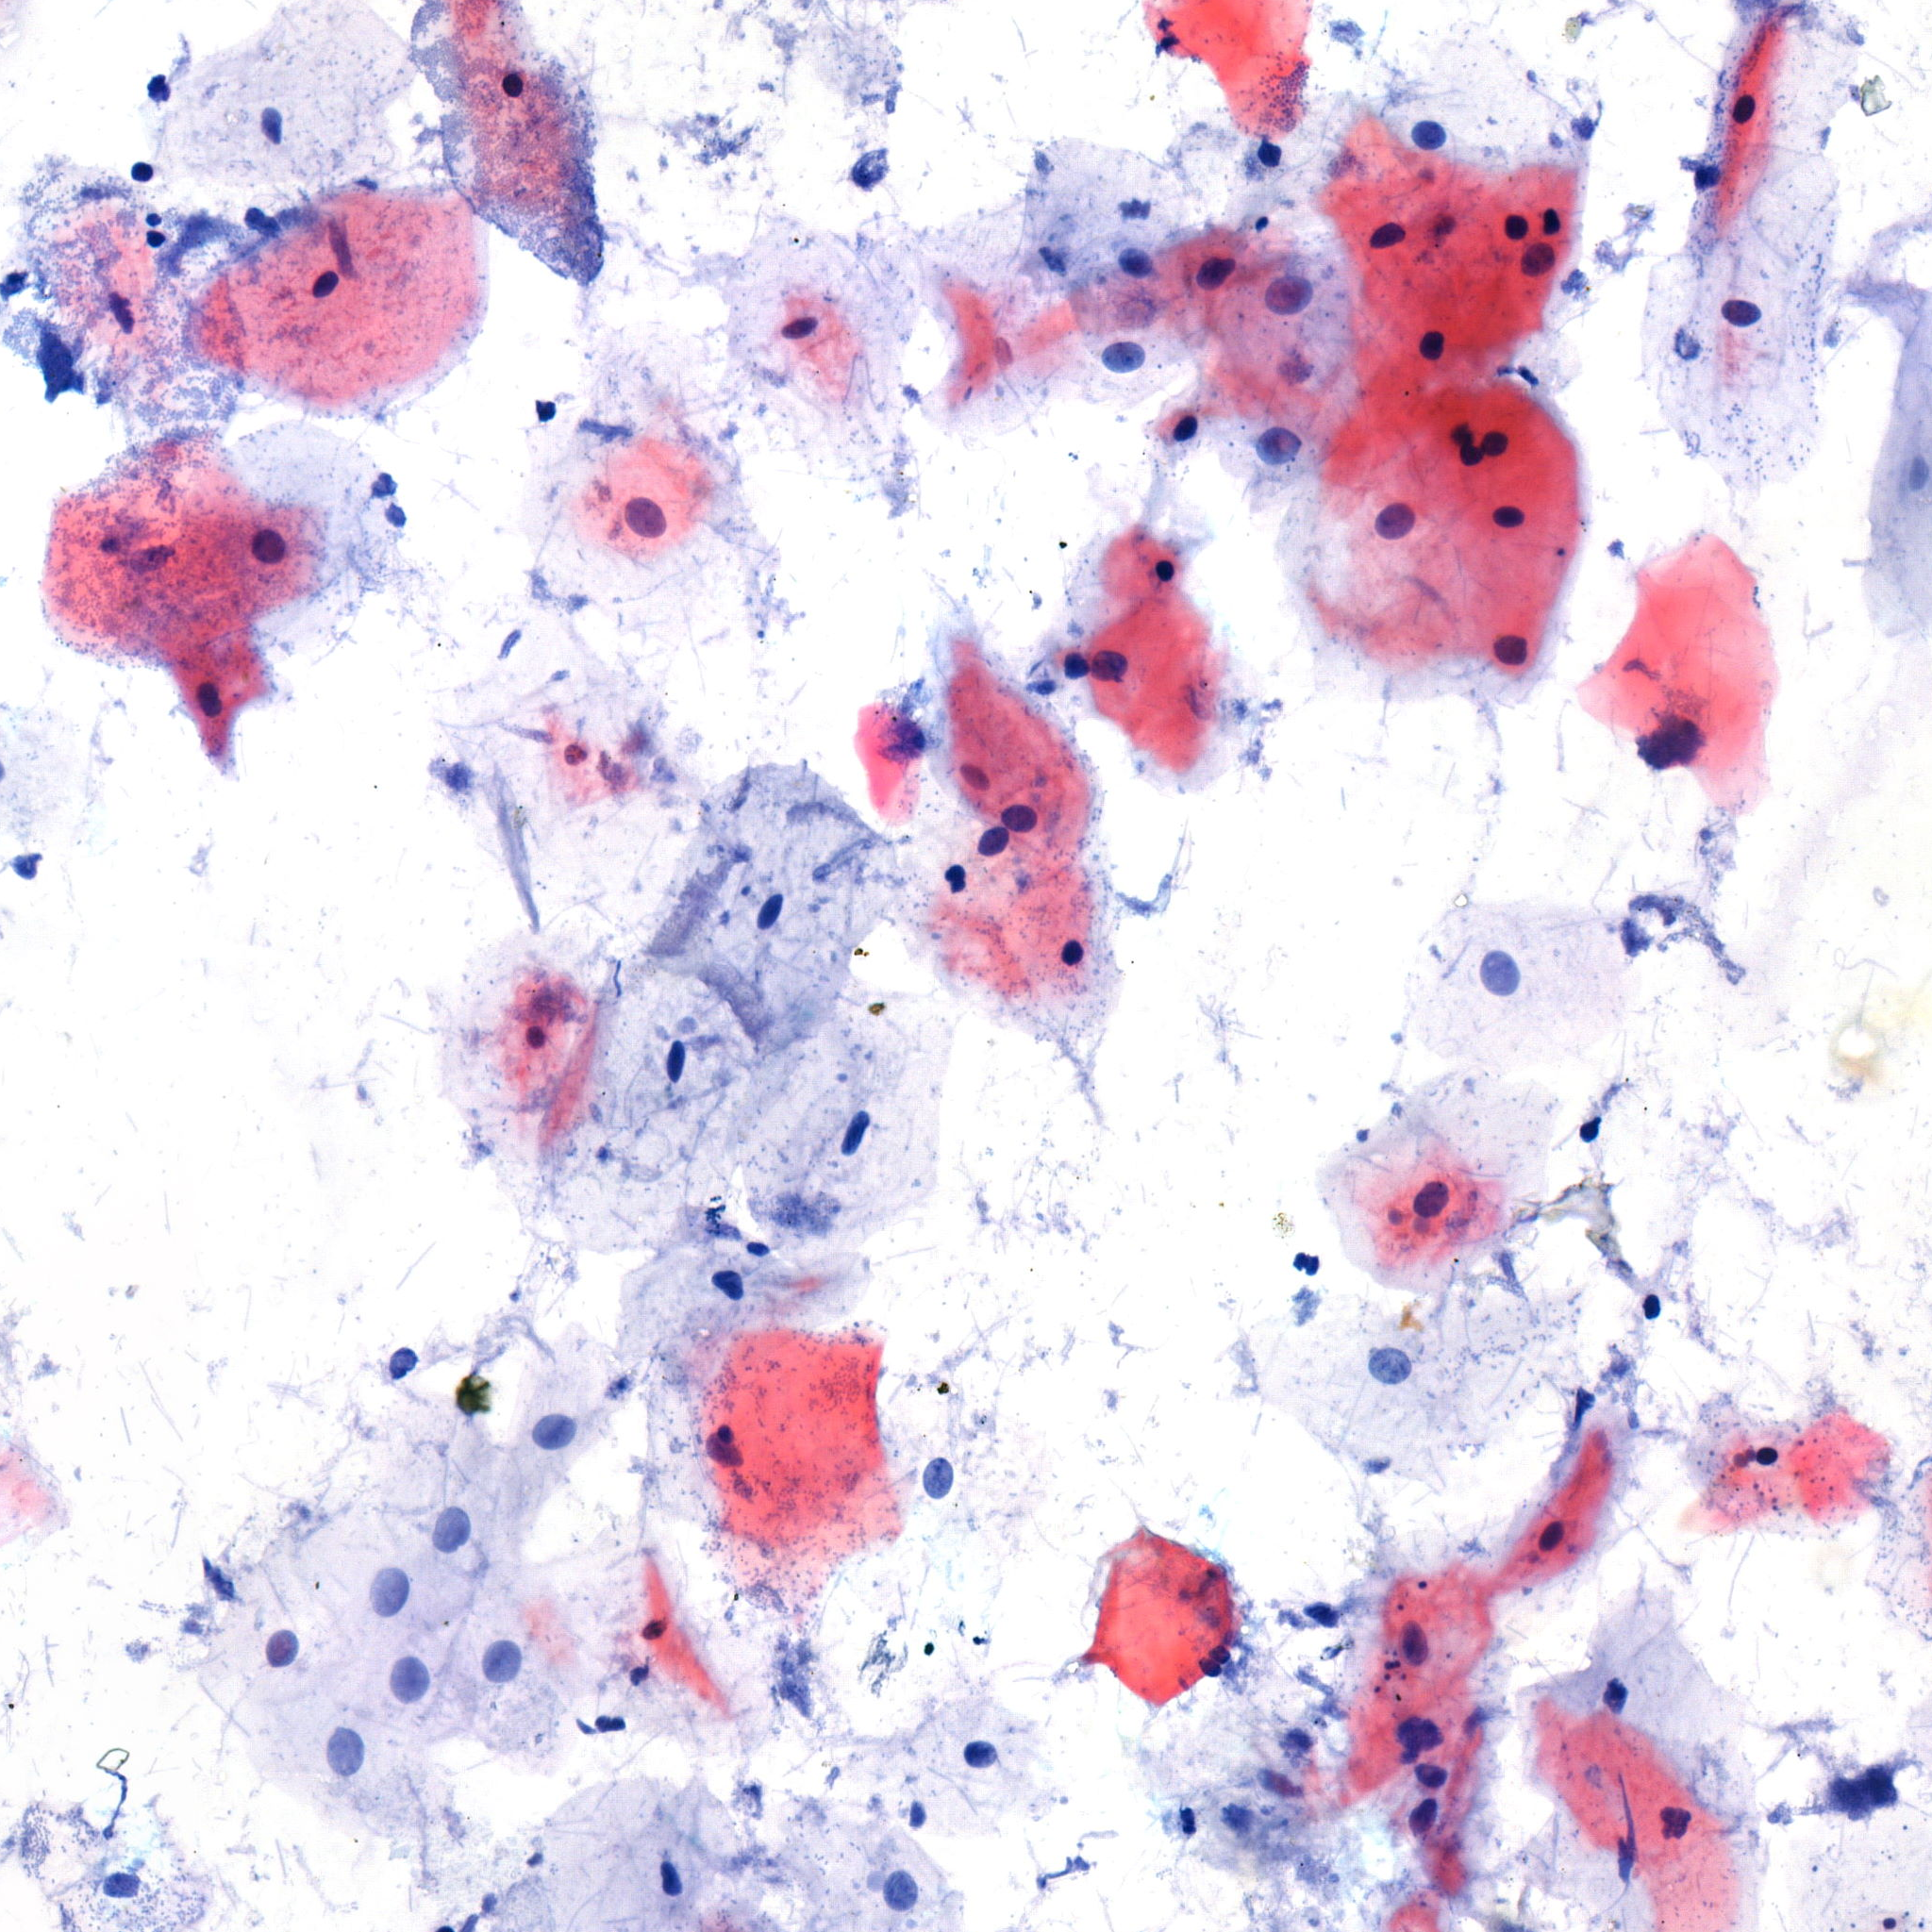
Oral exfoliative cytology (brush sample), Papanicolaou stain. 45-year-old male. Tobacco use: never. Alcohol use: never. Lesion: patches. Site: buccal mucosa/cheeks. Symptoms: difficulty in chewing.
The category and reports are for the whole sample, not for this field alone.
The sample was graded category I on a scale from I to IV: benign squamous cells without atypia.
Original report on the patient: Normal.
Later read of this slide: NILM.
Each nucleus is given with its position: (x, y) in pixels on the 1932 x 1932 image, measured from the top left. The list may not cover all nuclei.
Nuclei: (513, 84); (1743, 109); (271, 125); (1428, 134); (1387, 235); (1538, 259); (1135, 263); (1215, 273); (325, 284); (1288, 295); (121, 312); (799, 328); (1432, 345); (1123, 357); (1494, 444); (1278, 446); (1508, 516); (645, 518); (1395, 521); (268, 545); (1511, 651); (1109, 666); (209, 699); (974, 778); (1019, 818); (993, 841); (1072, 953); (535, 1036); (1431, 1199); (724, 1450); (1551, 1535); (1414, 1643); (1423, 1817); (1676, 1822)